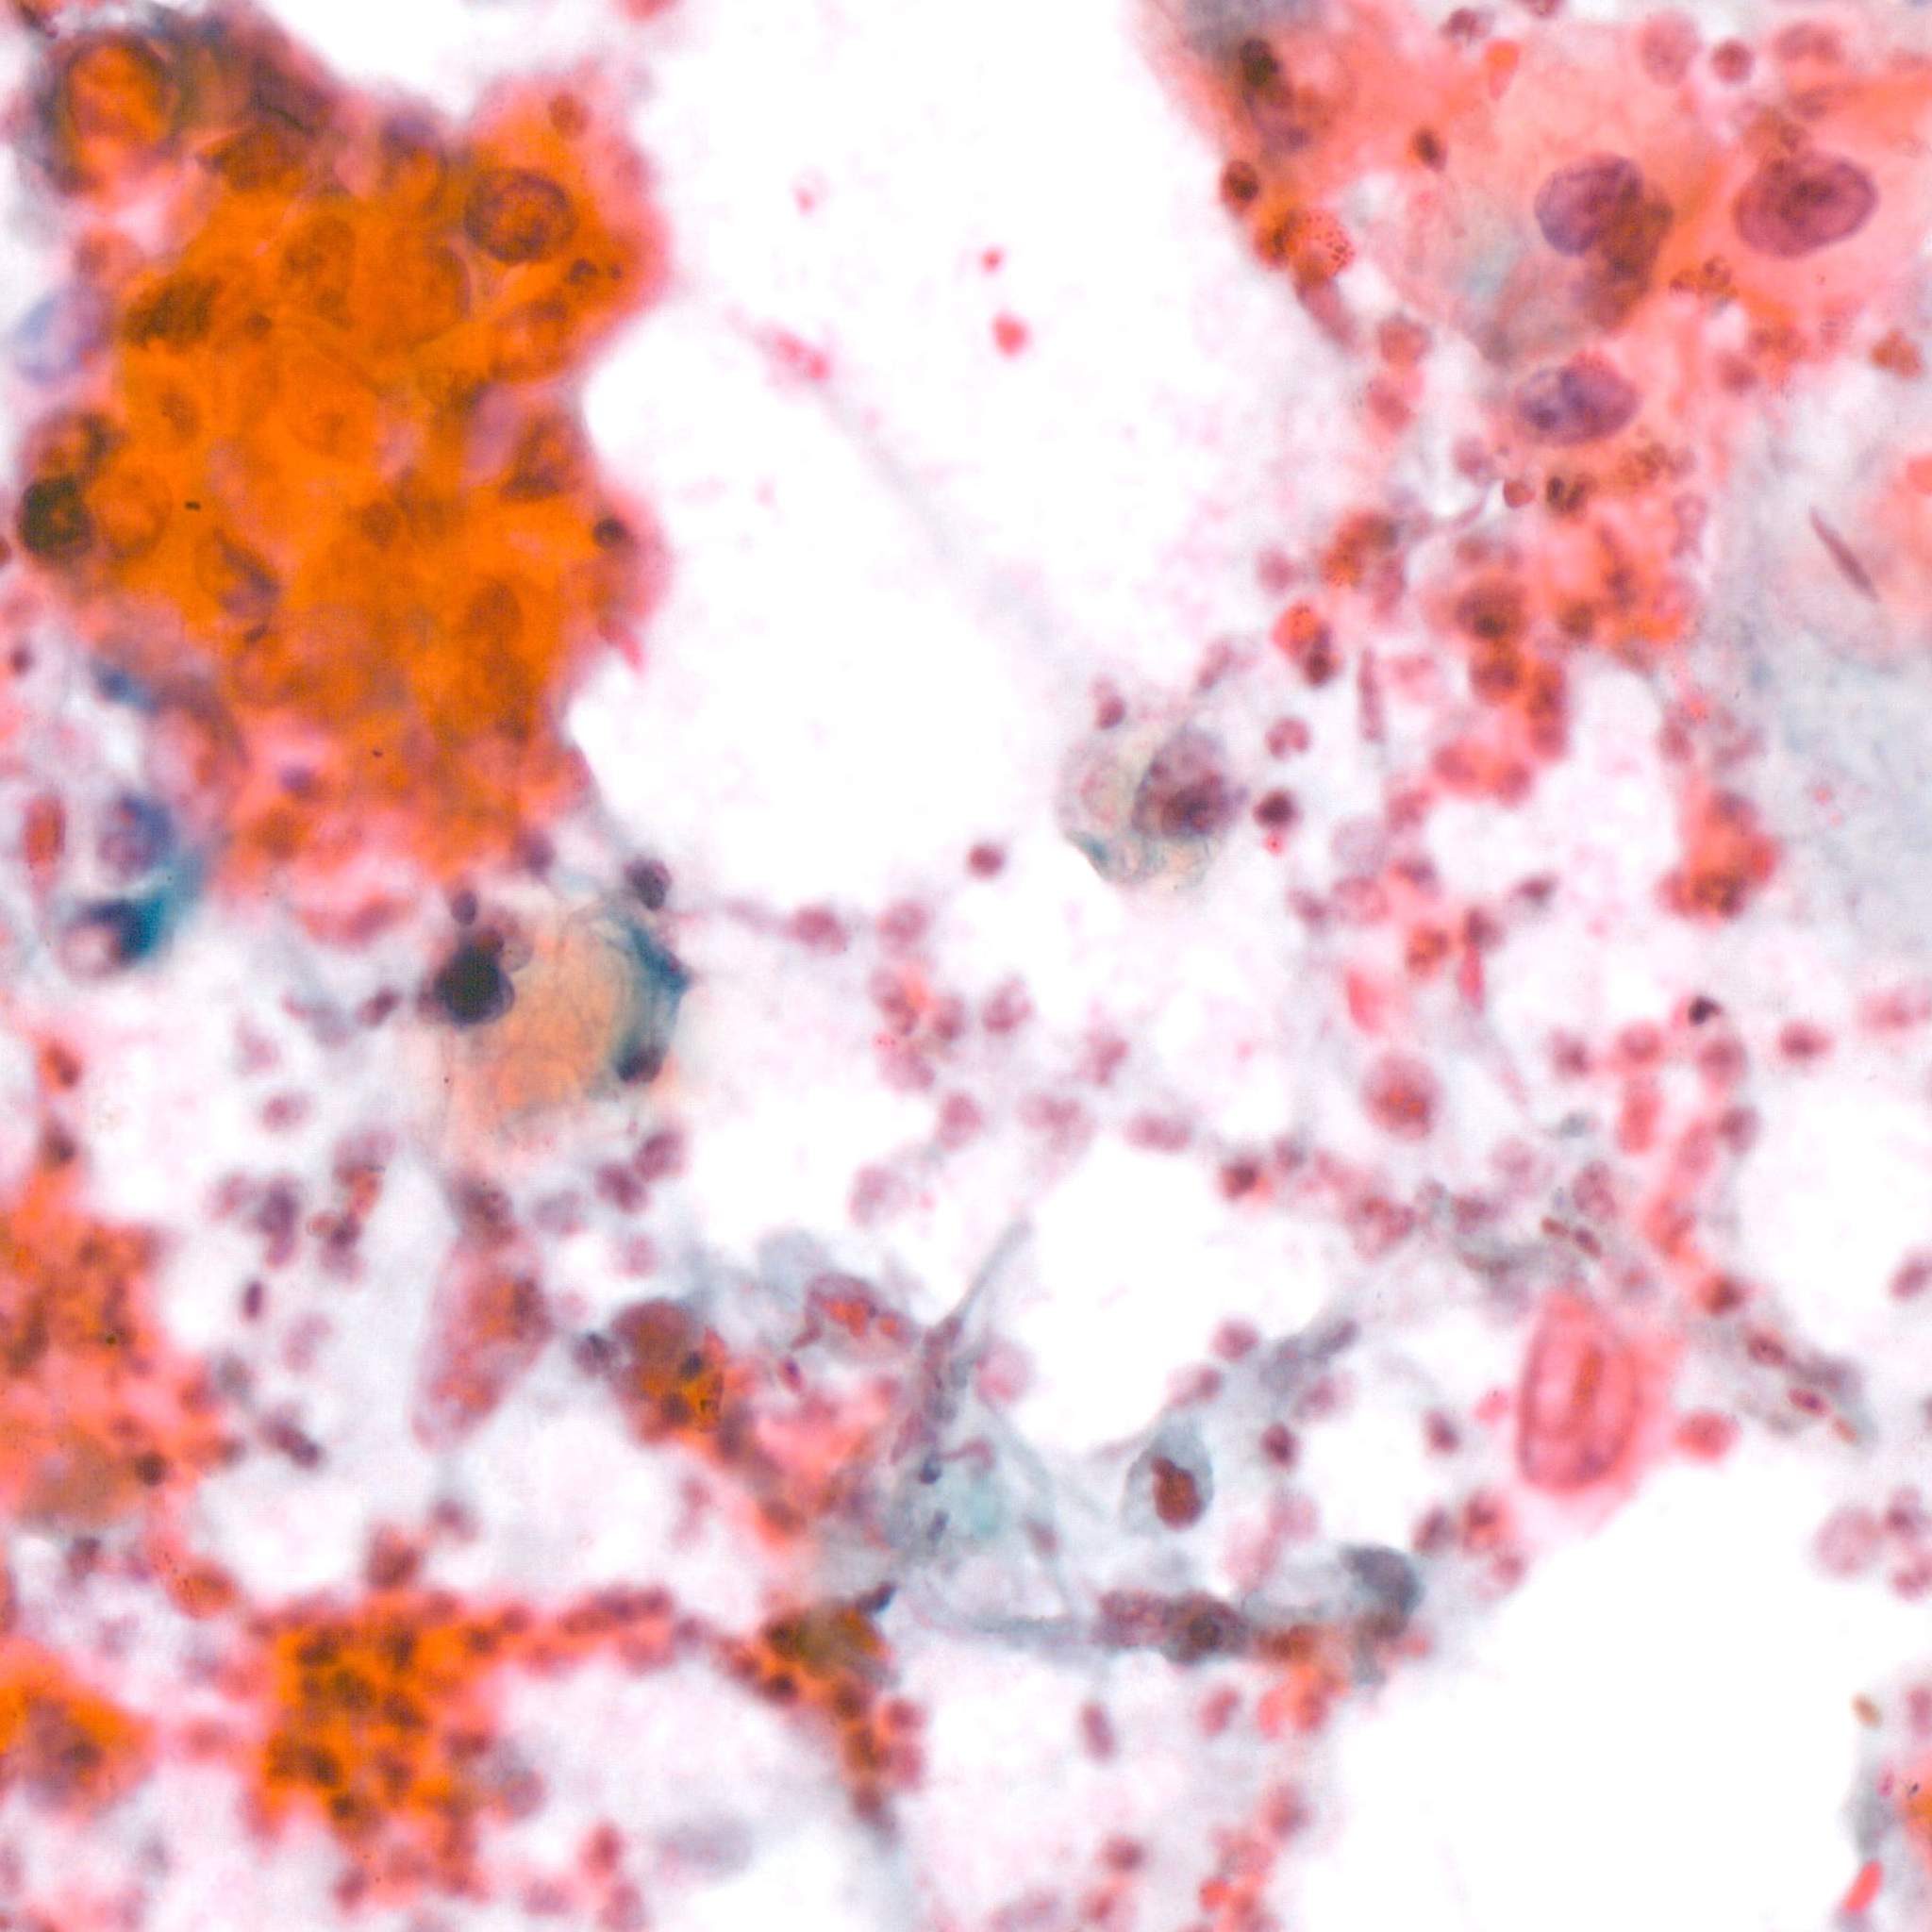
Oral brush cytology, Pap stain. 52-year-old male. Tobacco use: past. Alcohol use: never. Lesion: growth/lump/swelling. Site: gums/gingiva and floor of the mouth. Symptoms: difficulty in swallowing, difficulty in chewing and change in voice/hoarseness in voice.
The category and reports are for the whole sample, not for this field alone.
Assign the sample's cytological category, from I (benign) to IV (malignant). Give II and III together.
Category IV: malignant cells.
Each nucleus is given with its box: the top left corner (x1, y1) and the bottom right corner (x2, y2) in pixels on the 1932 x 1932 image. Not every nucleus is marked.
Nuclei: x1=1238, y1=36, x2=1281, y2=108; x1=1729, y1=153, x2=1874, y2=254; x1=1539, y1=157, x2=1636, y2=257; x1=466, y1=168, x2=578, y2=263; x1=1510, y1=359, x2=1641, y2=437; x1=1459, y1=574, x2=1528, y2=644
First report, for the patient: Squamous cell carcinoma.
Second report, for this slide: Cell scant, binucleation, crumpled chromatin visible; SCC.